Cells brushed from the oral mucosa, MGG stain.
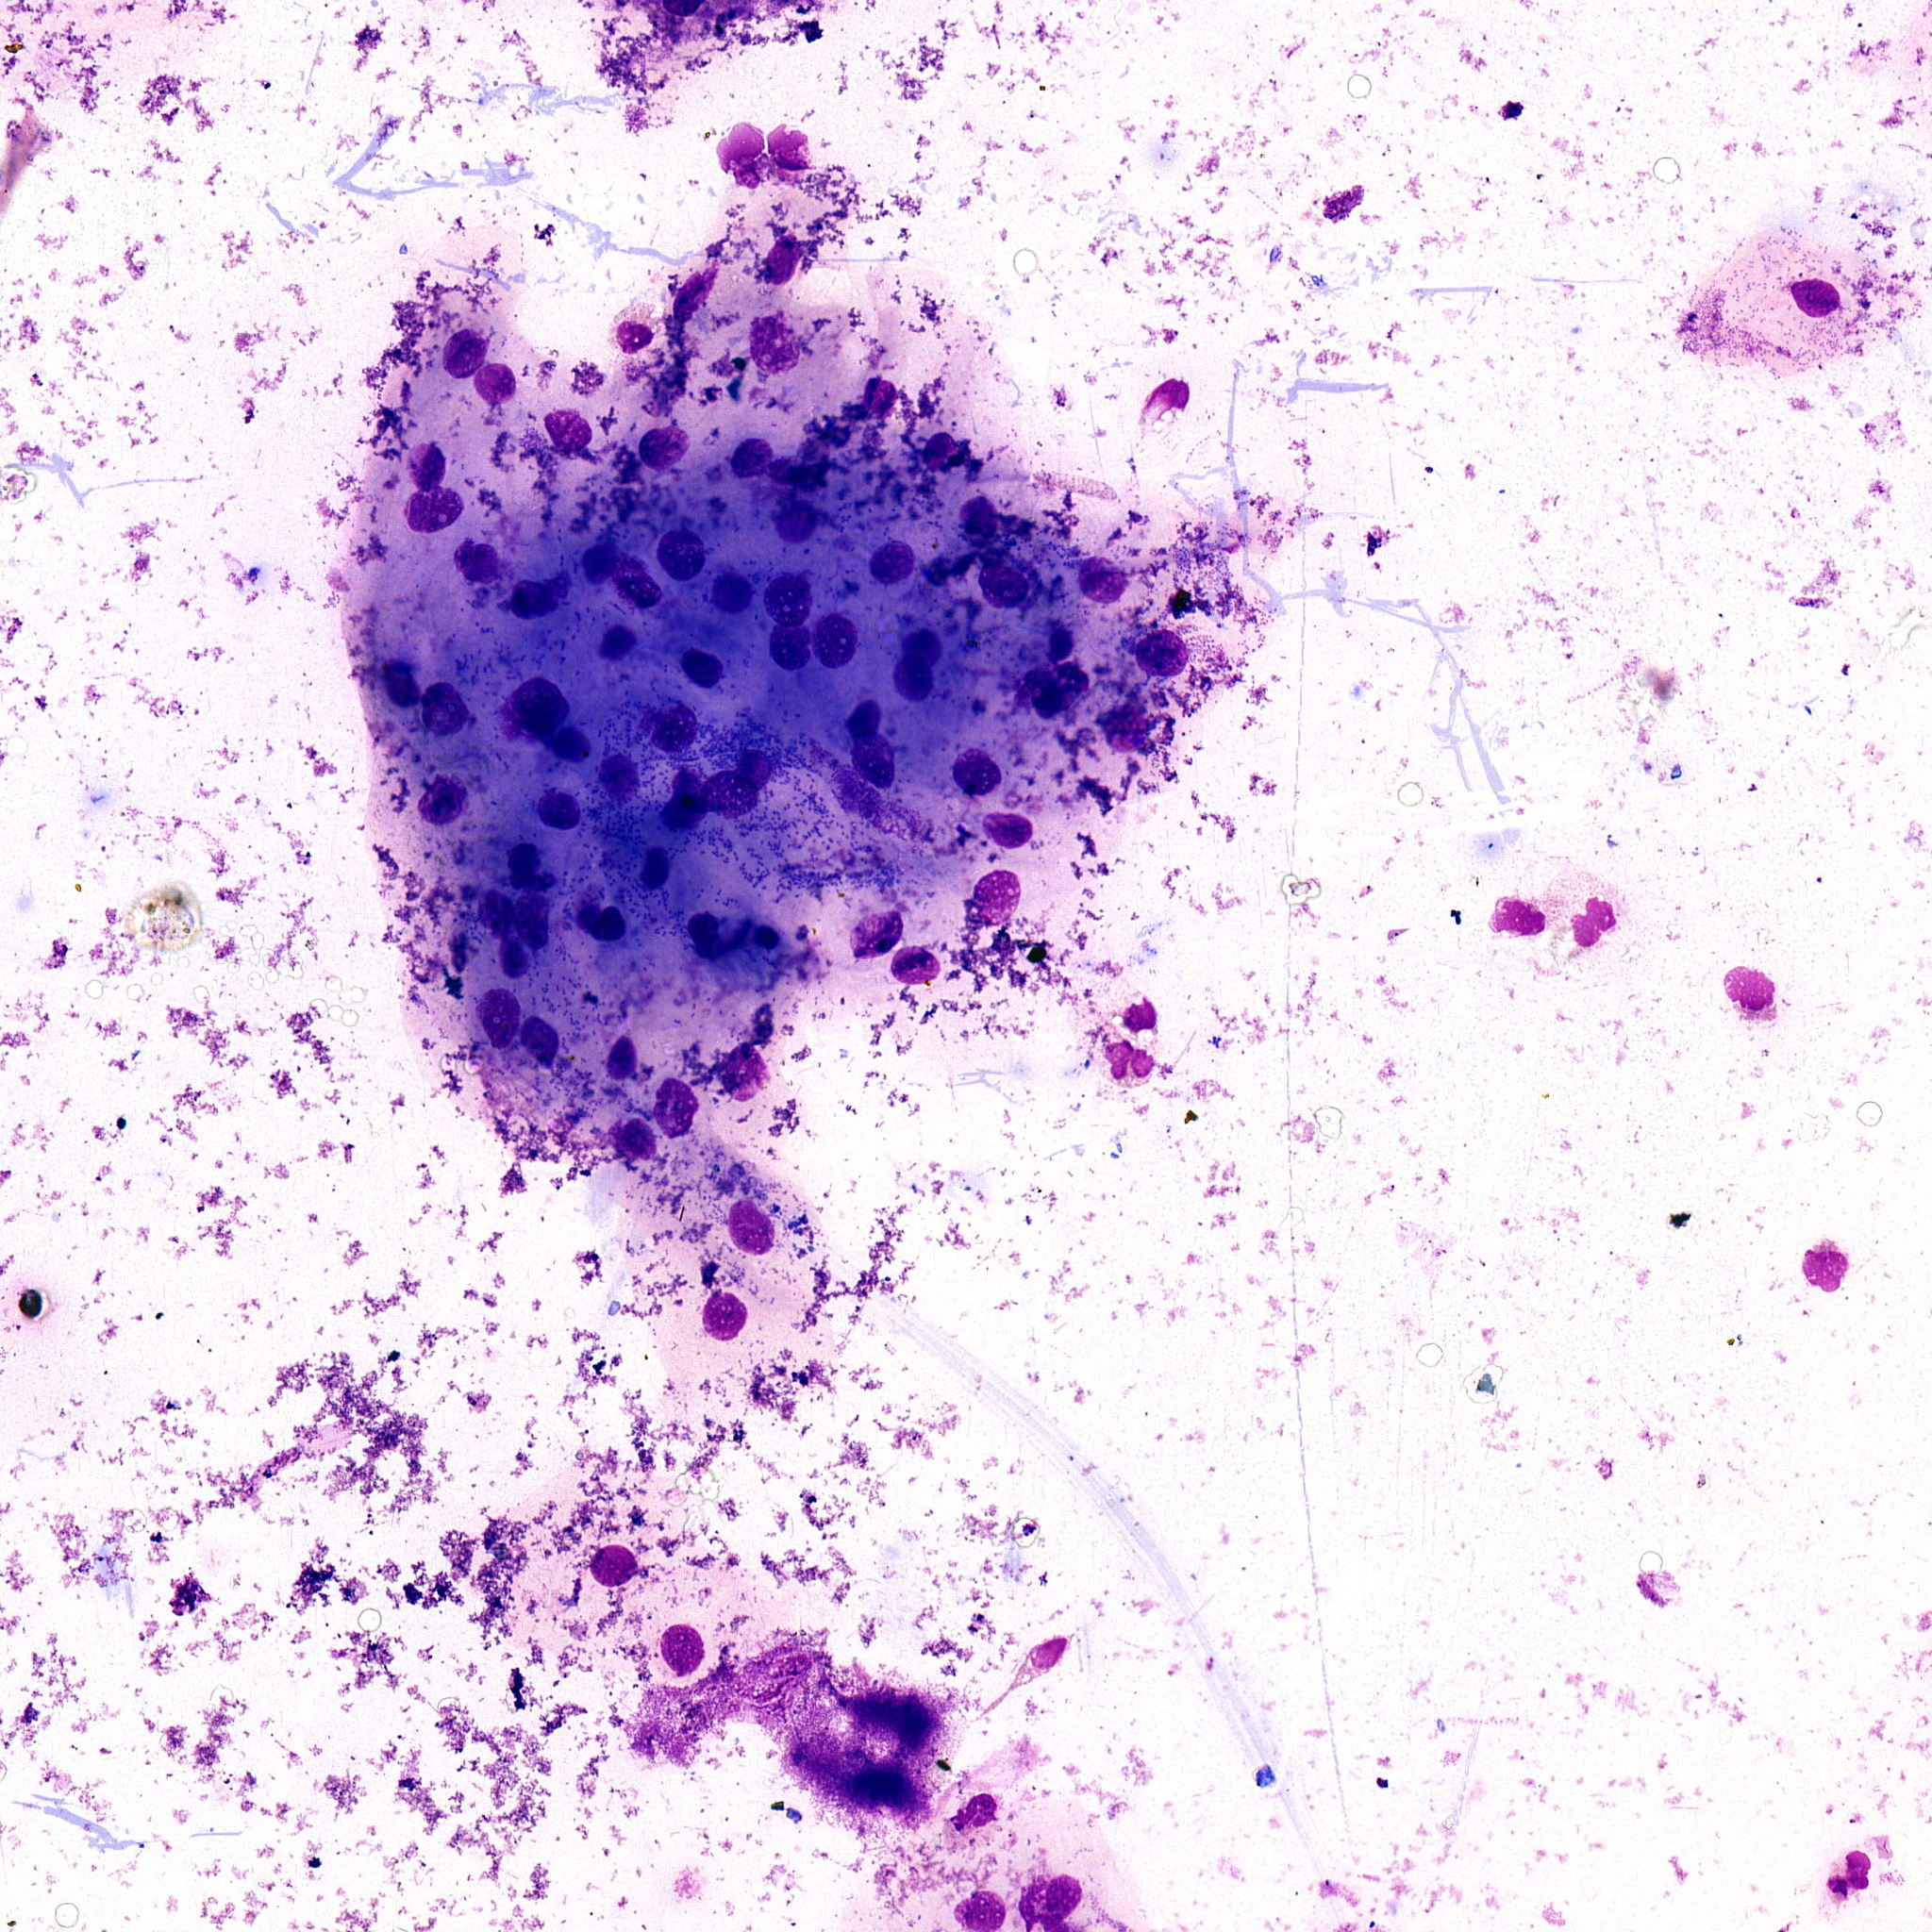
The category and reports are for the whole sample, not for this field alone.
Cytological category of the sample: II or III of IV, changes from mild to suspicious, short of a definite malignant diagnosis.
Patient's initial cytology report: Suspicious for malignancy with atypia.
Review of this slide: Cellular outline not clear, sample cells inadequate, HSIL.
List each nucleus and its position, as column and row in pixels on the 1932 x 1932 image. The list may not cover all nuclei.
Nuclei: column 1815, row 298; column 775, row 344; column 466, row 354; column 495, row 383; column 567, row 431; column 663, row 448; column 939, row 451; column 750, row 458; column 426, row 466; column 433, row 509; column 979, row 518; column 796, row 520; column 680, row 553; column 892, row 561; column 476, row 562; column 600, row 563; column 1102, row 580; column 1004, row 585; column 731, row 592; column 535, row 600; column 786, row 601; column 833, row 639; column 617, row 641; column 921, row 648; column 1162, row 653; column 700, row 667; column 913, row 681; column 401, row 683; column 542, row 705; column 445, row 708; column 864, row 719; column 674, row 728; column 872, row 761; column 976, row 772; column 619, row 778; column 731, row 795; column 443, row 799; column 558, row 812; column 1006, row 829; column 654, row 868; column 997, row 897; column 533, row 921; column 600, row 922; column 876, row 934; column 706, row 937; column 513, row 957; column 915, row 966; column 498, row 1018; column 538, row 1041; column 622, row 1057; column 743, row 1073; column 676, row 1108; column 750, row 1227; column 724, row 1315; column 614, row 1566; column 681, row 1650; column 1064, row 1899; column 979, row 1911